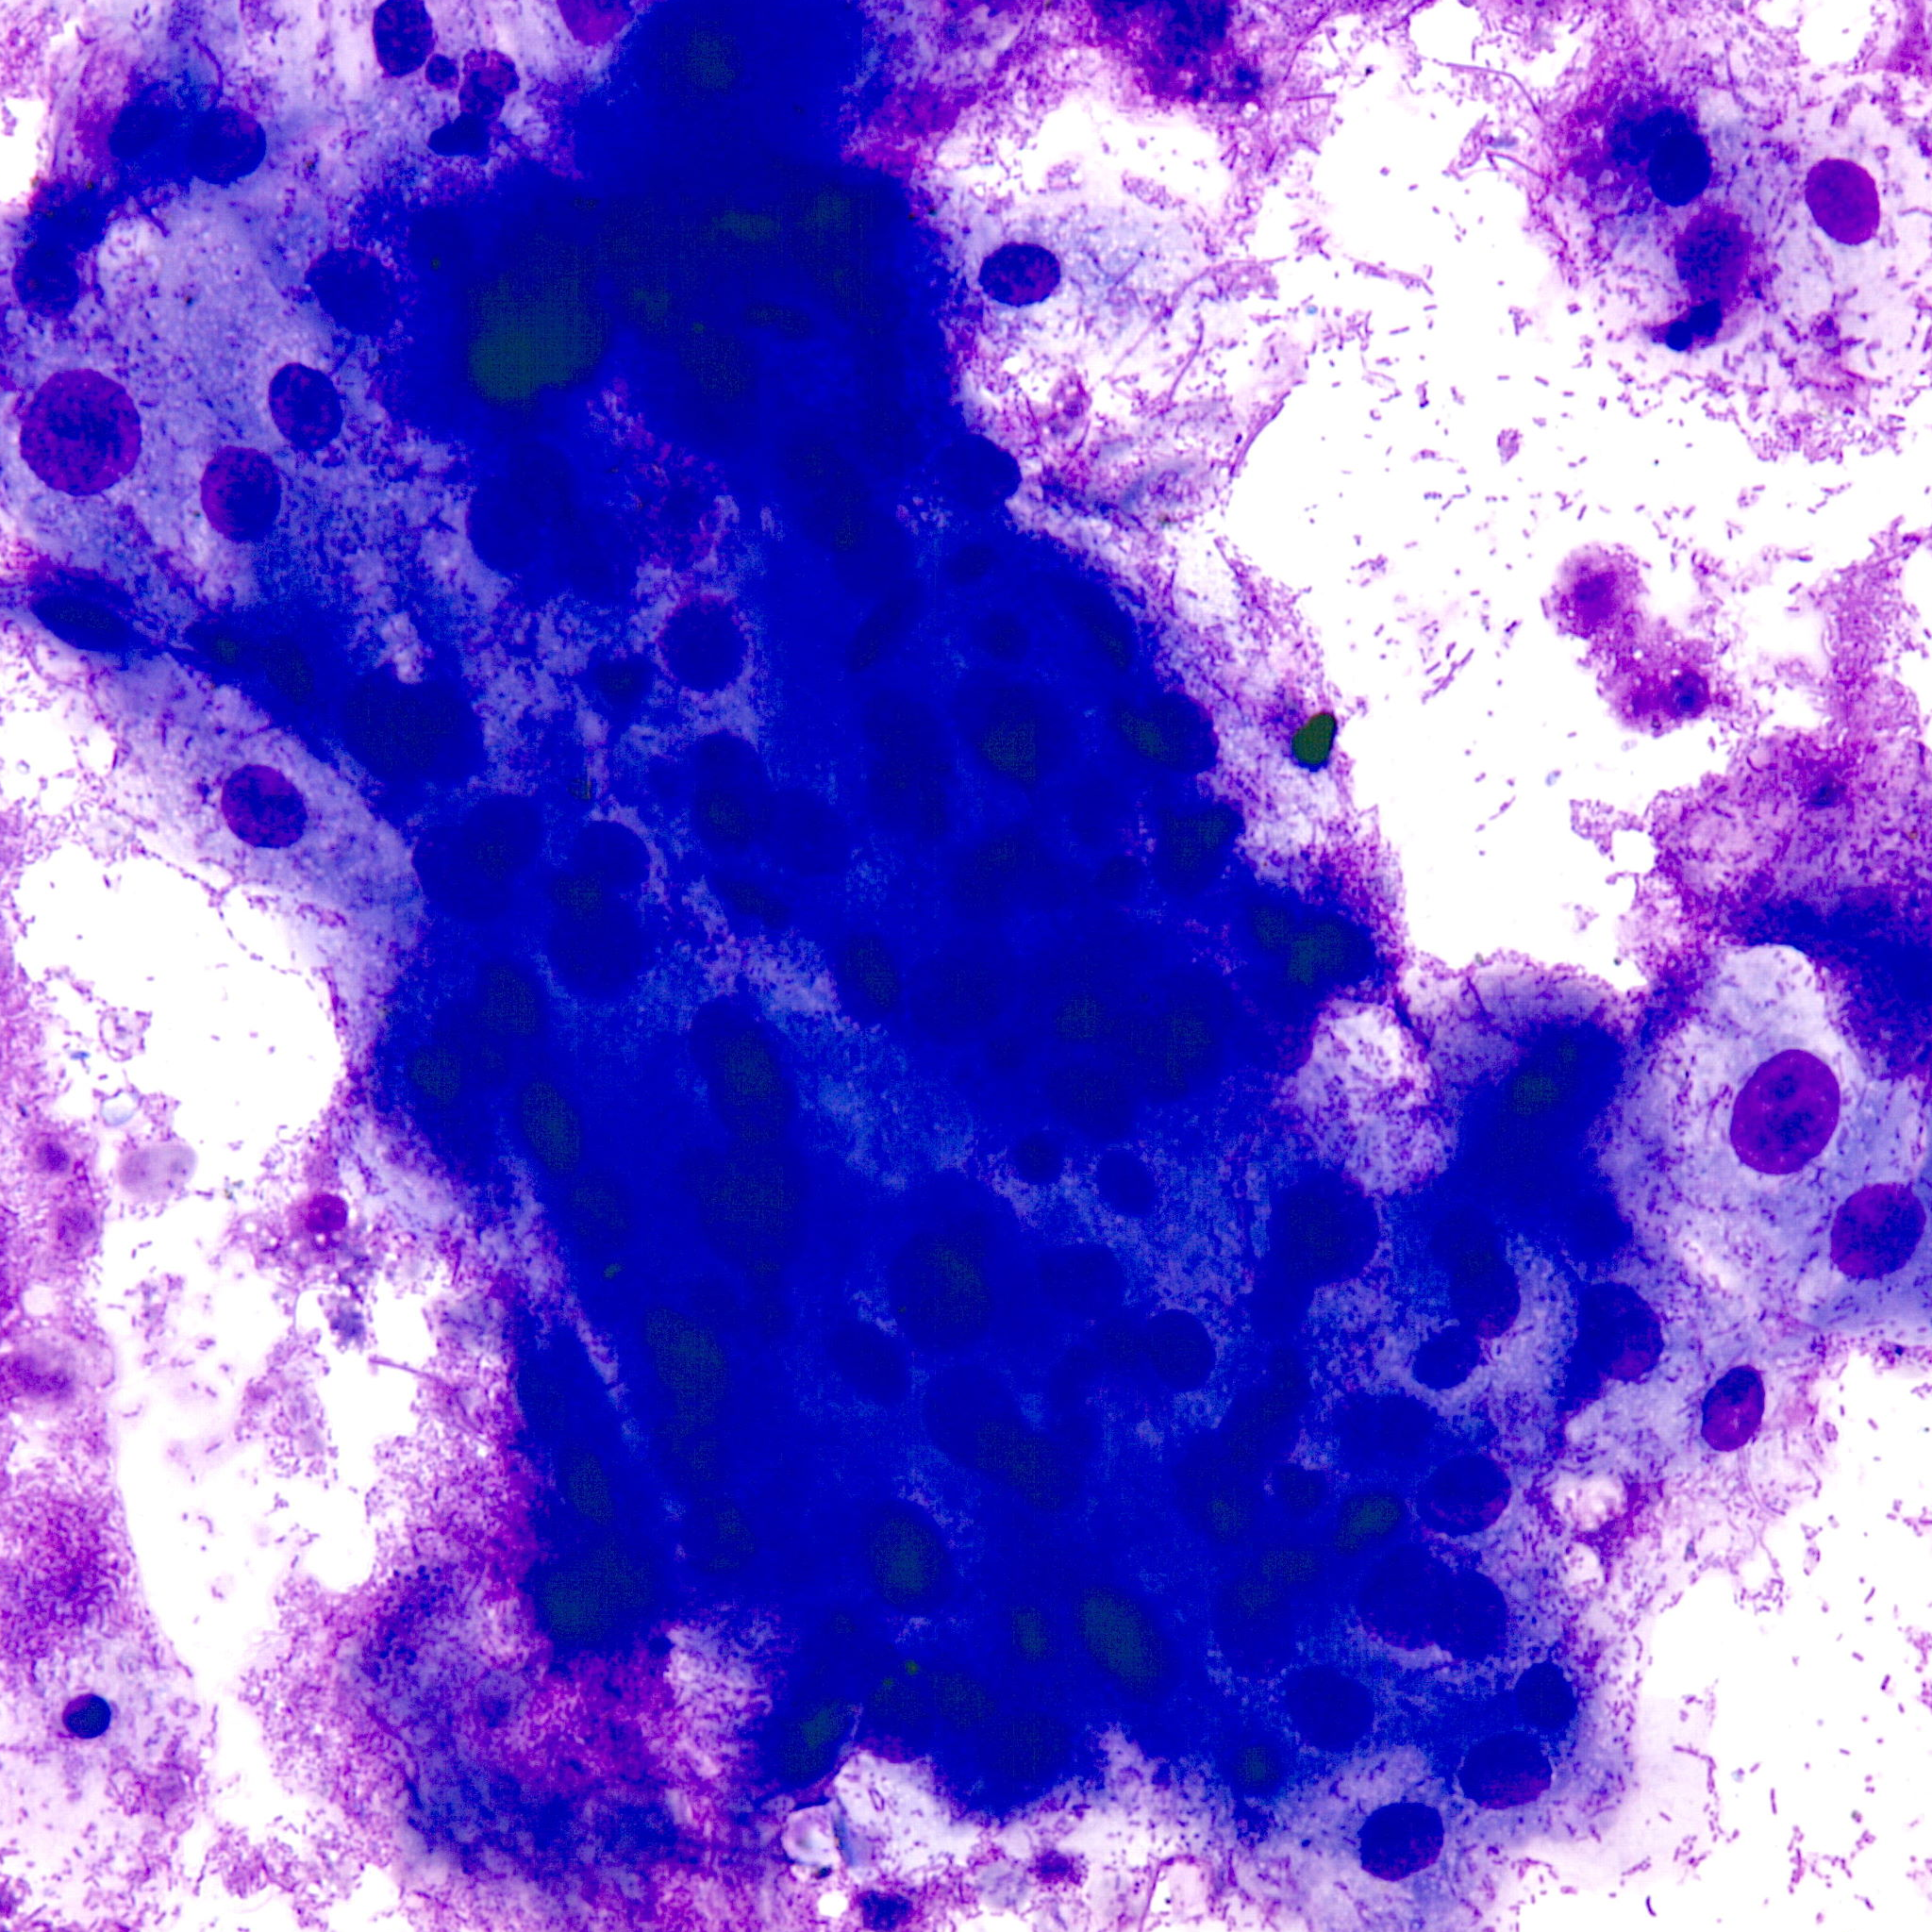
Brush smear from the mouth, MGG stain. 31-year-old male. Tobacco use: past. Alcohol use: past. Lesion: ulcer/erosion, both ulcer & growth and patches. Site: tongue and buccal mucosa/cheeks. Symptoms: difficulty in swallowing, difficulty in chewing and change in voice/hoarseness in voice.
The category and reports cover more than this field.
Cytological category of the sample: II or III of IV, changes from mild to suspicious, short of a definite malignant diagnosis.
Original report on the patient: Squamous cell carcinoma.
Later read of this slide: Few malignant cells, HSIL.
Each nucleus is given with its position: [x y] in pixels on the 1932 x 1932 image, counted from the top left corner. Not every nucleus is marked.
Nuclei: [403 37]; [1841 202]; [1020 275]; [305 408]; [78 432]; [241 494]; [265 805]; [1785 1113]; [1878 1232]; [1617 1332]; [1731 1407]; [1506 1771]; [1402 1839]